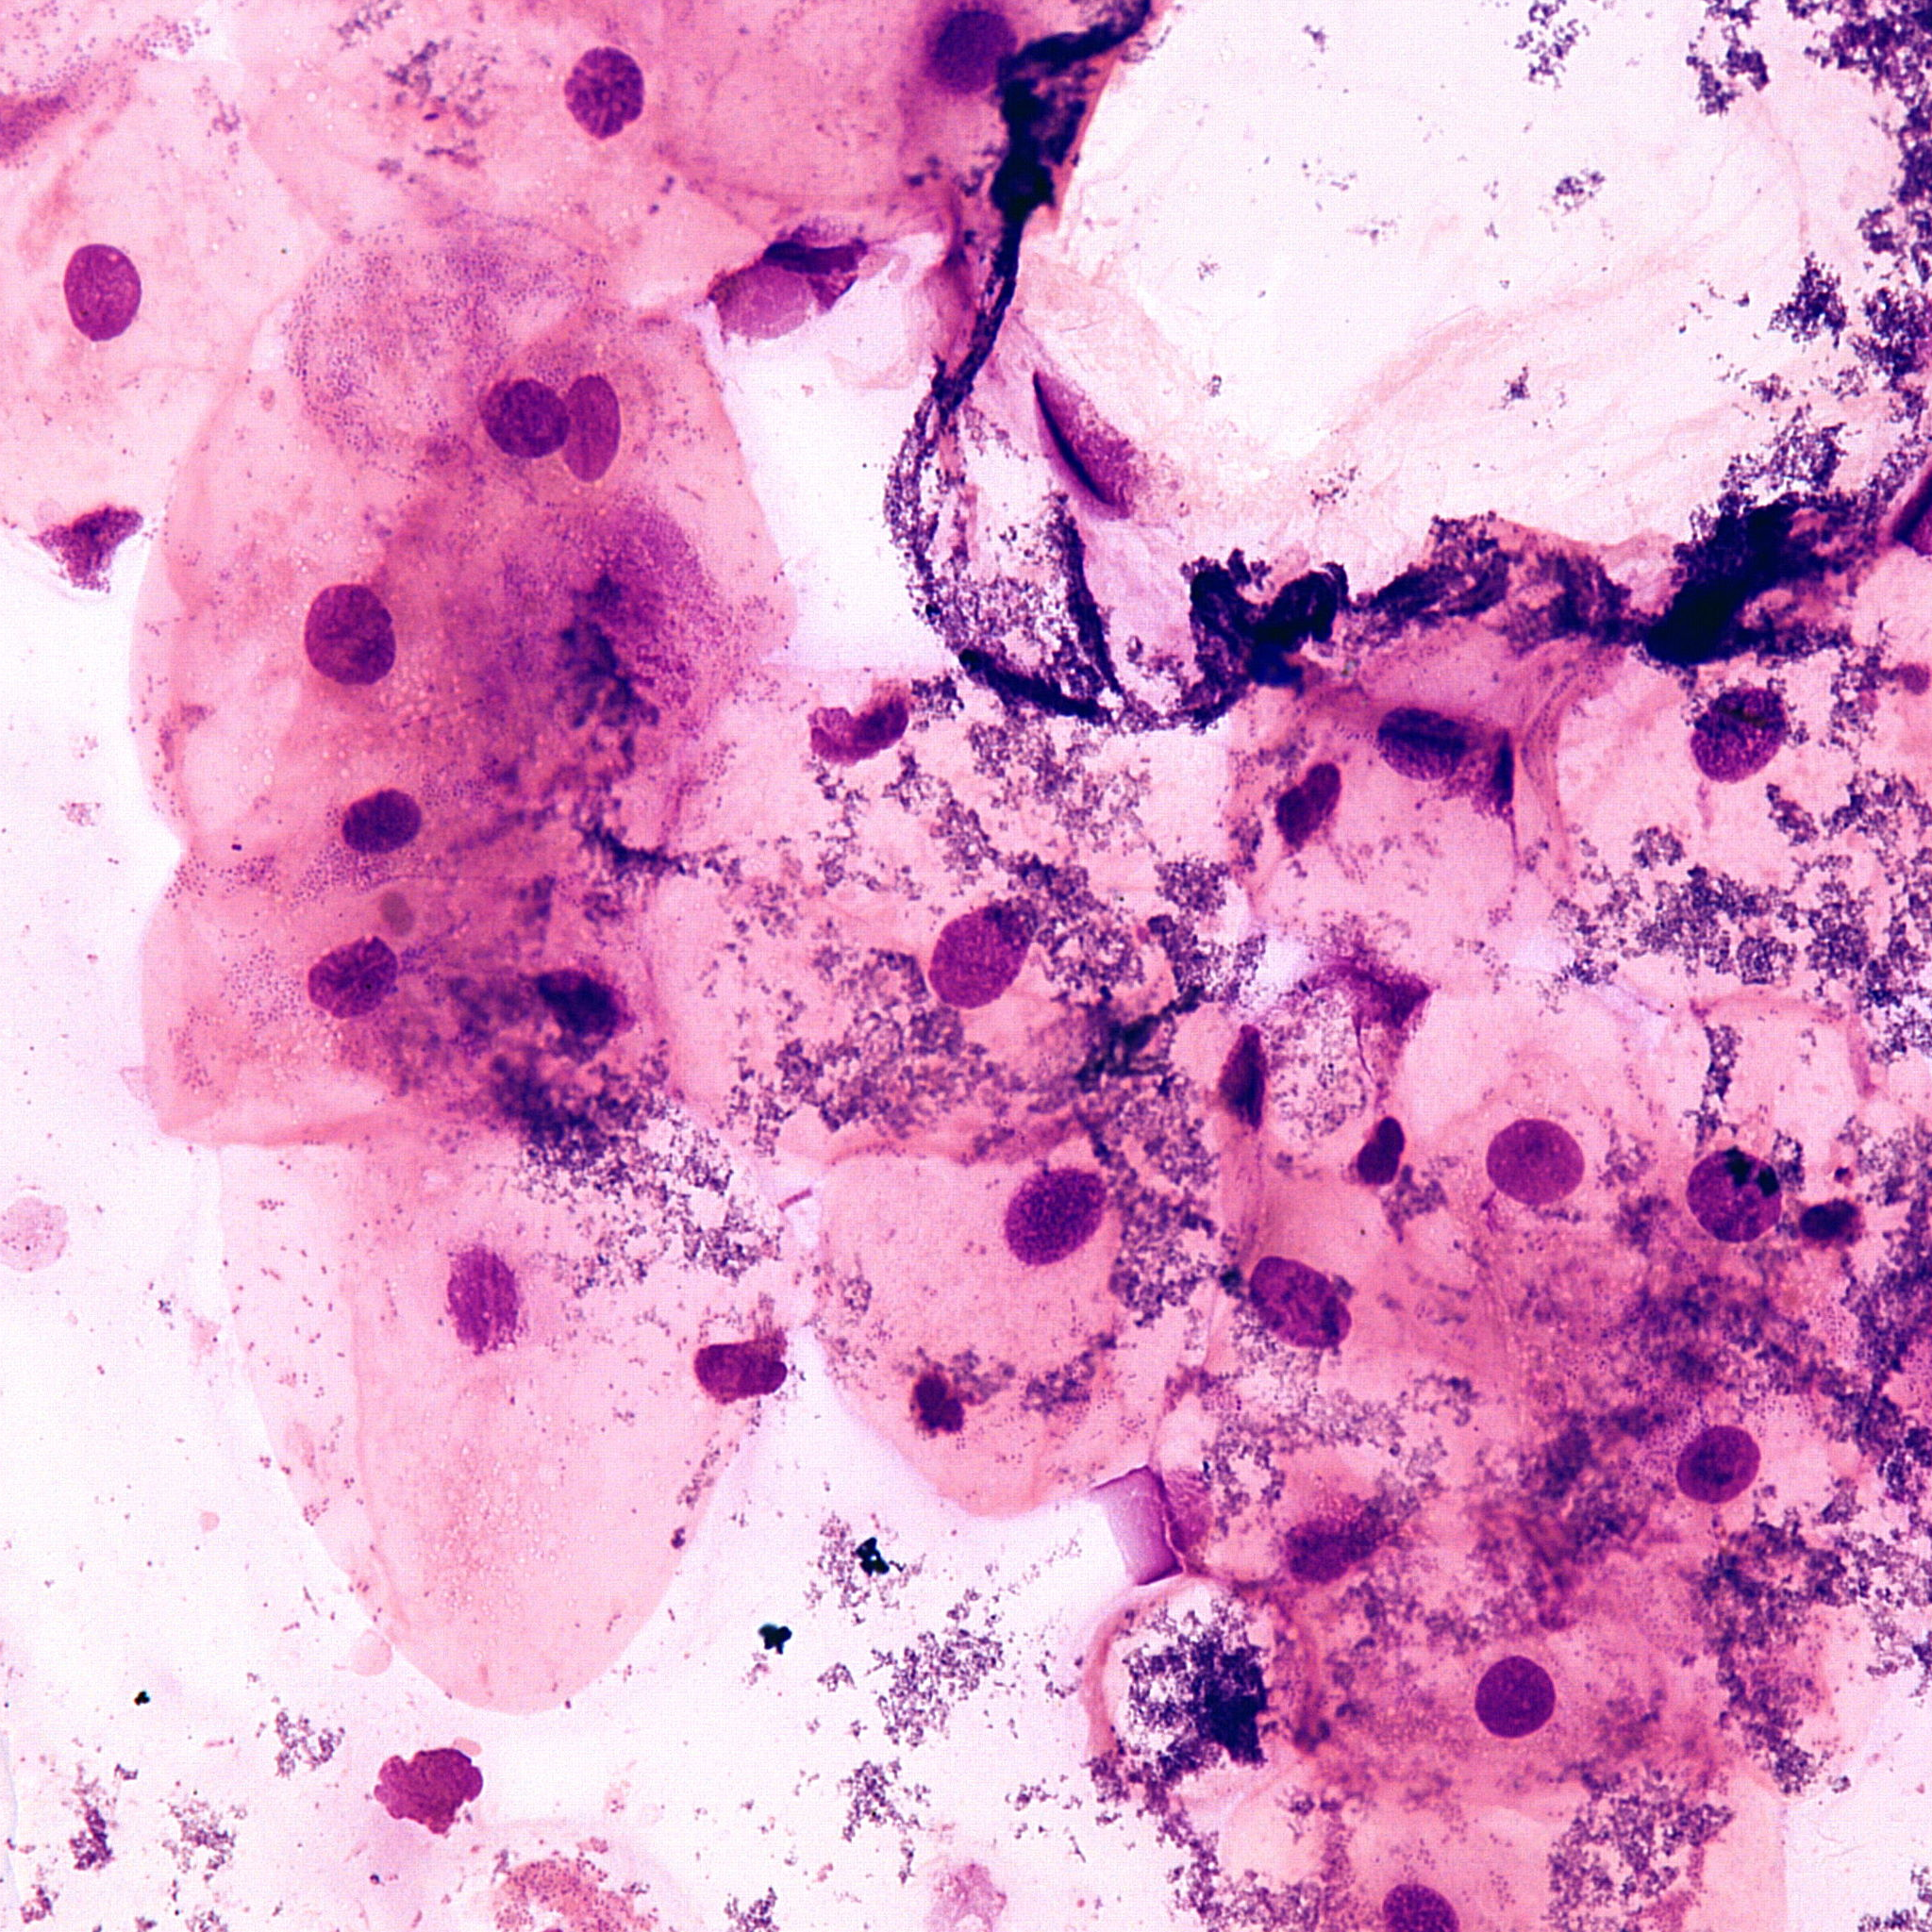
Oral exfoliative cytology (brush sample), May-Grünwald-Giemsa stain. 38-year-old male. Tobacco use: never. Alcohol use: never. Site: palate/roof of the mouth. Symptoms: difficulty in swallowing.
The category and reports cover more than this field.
Cytological category of the sample: I of IV, benign squamous cells without atypia.
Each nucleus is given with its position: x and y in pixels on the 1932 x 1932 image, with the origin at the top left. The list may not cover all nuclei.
Nuclei: x=970, y=46; x=604, y=93; x=101, y=292; x=523, y=419; x=591, y=429; x=350, y=633; x=1738, y=736; x=1421, y=741; x=380, y=822; x=979, y=957; x=352, y=979; x=1535, y=1162; x=1734, y=1197; x=1055, y=1217; x=484, y=1300; x=1301, y=1303; x=1718, y=1465; x=1516, y=1696; x=1421, y=1908
Patient's initial cytology report: Normal.
Review of this slide: NILM.